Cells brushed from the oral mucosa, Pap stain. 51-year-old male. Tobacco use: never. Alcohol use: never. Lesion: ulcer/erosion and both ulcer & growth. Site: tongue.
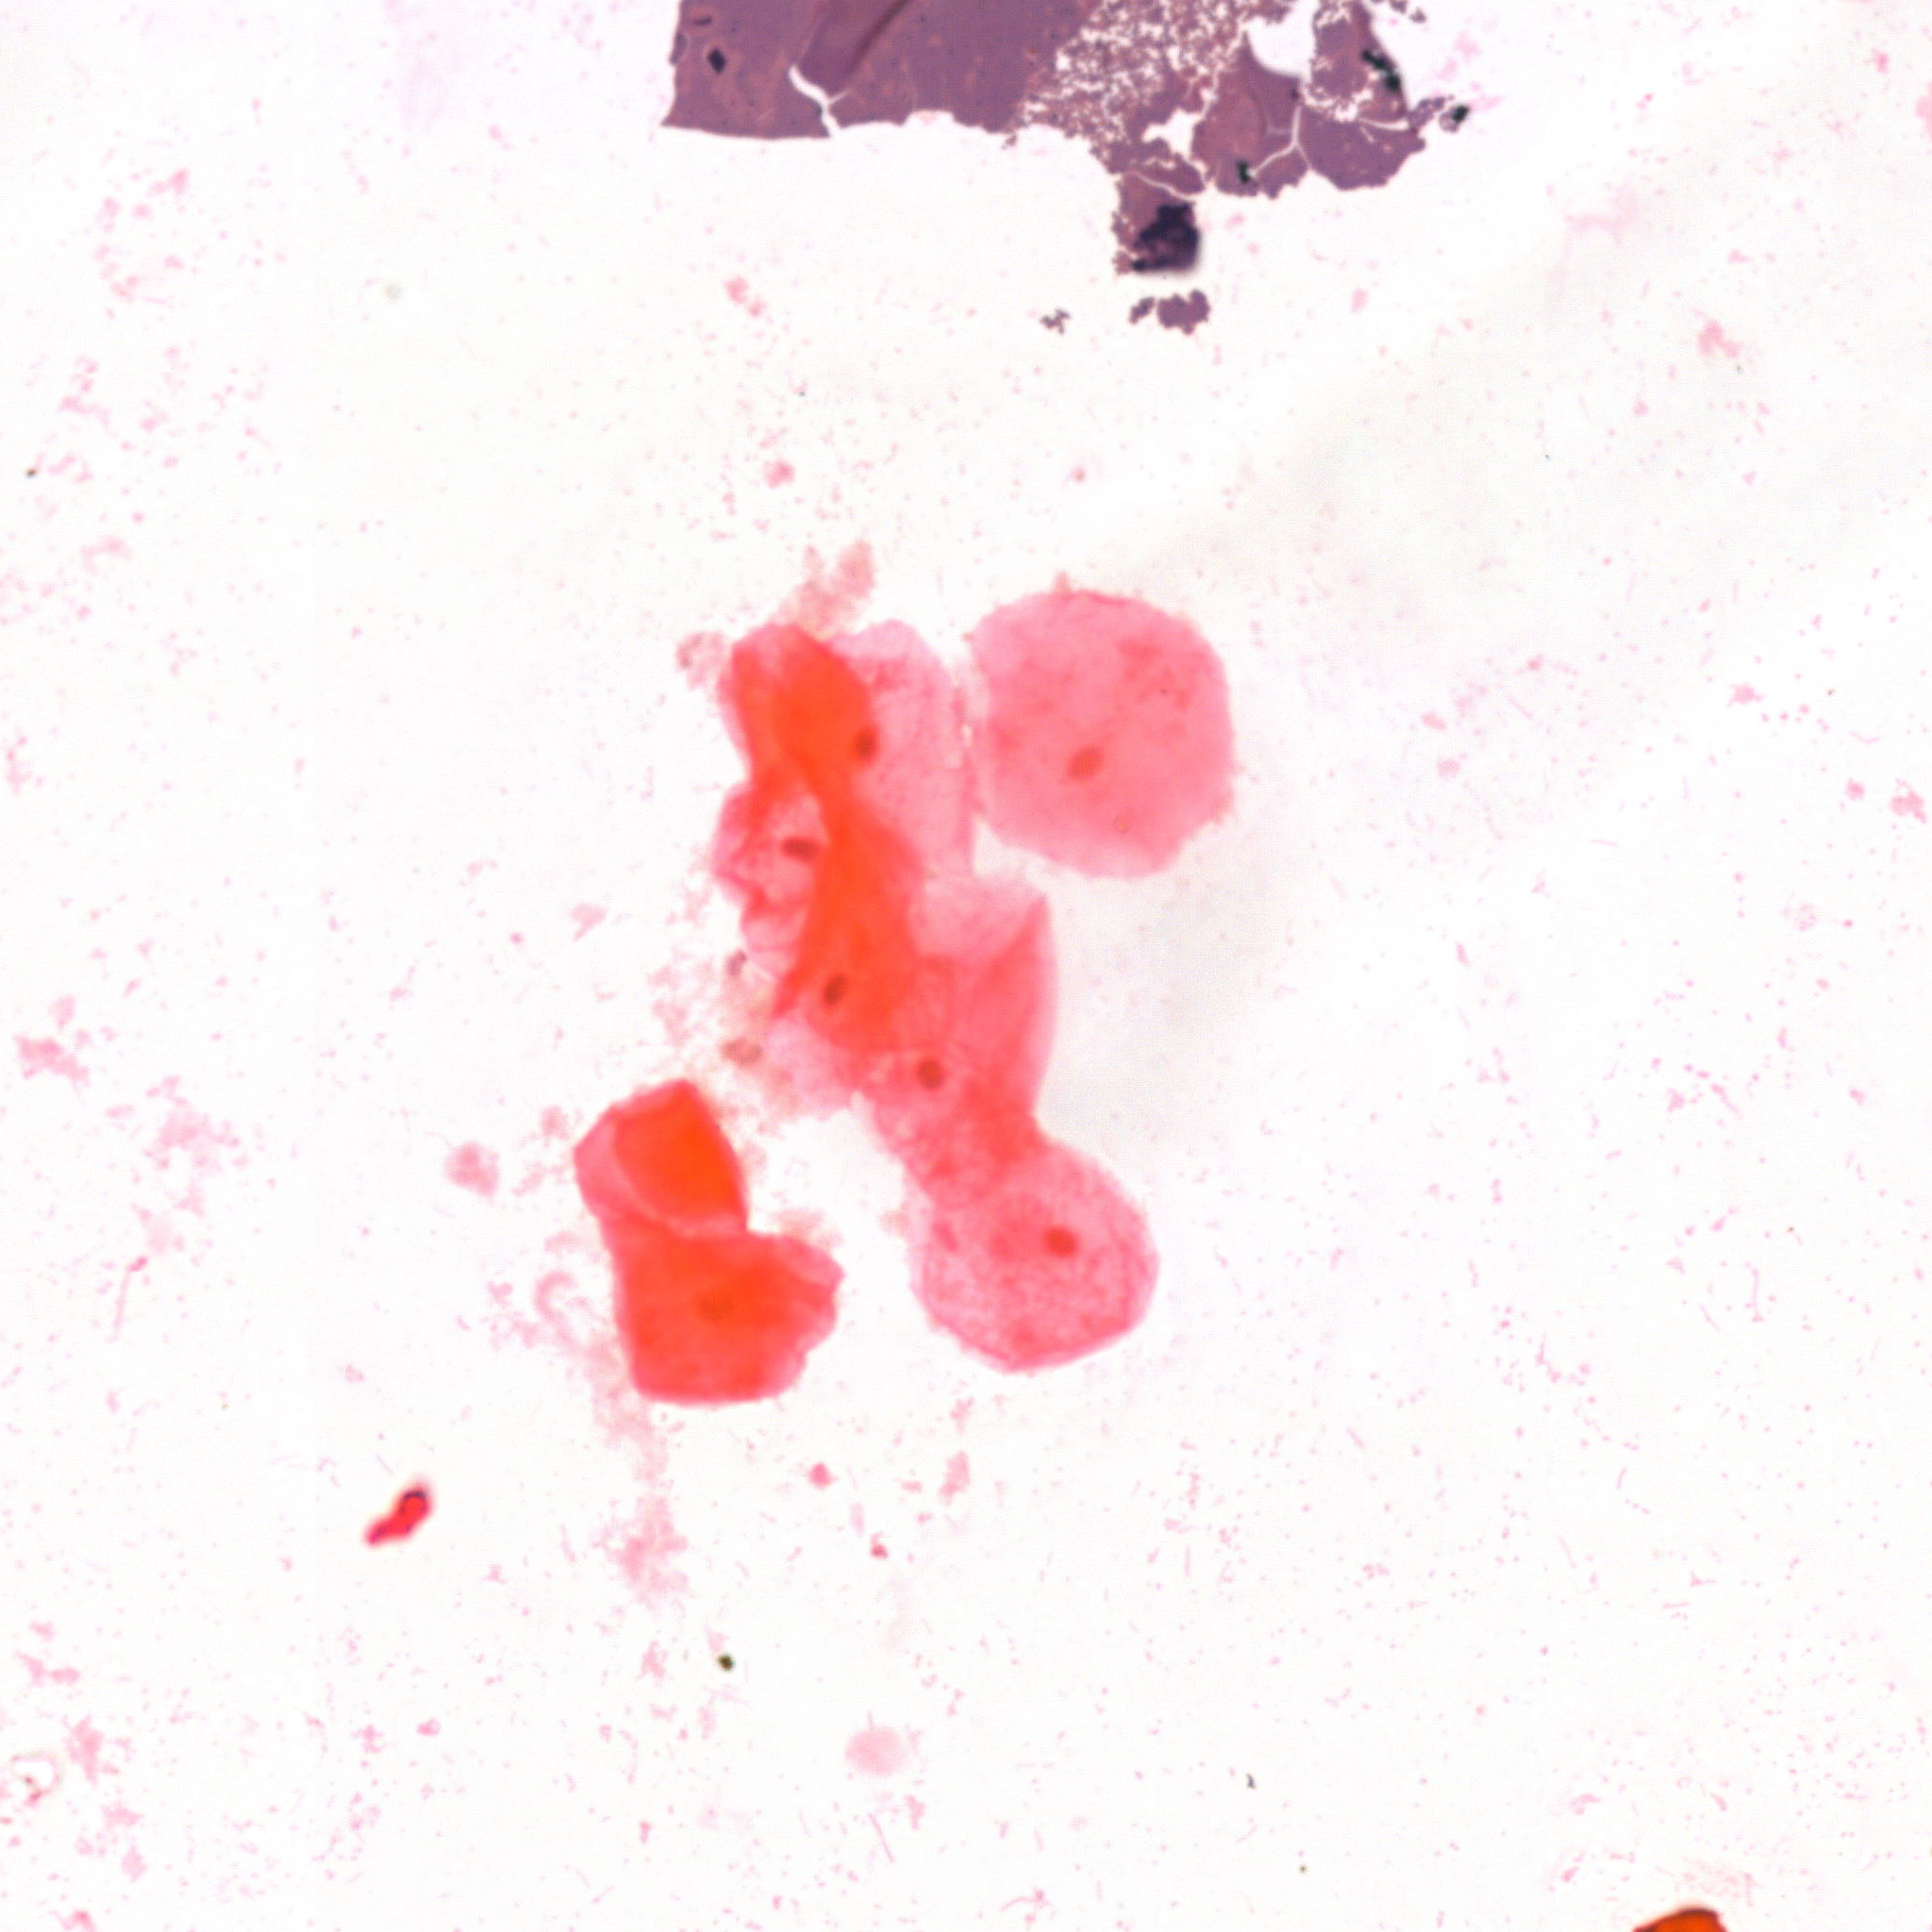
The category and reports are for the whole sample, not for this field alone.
Sample category IV (scale I to IV): malignant cells.
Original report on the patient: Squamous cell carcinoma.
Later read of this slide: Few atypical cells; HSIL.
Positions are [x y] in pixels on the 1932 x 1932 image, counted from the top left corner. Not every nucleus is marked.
Nuclei: [869 744]; [1086 763]; [803 850]; [835 991]; [932 1074]; [1059 1241]; [1681 1920]